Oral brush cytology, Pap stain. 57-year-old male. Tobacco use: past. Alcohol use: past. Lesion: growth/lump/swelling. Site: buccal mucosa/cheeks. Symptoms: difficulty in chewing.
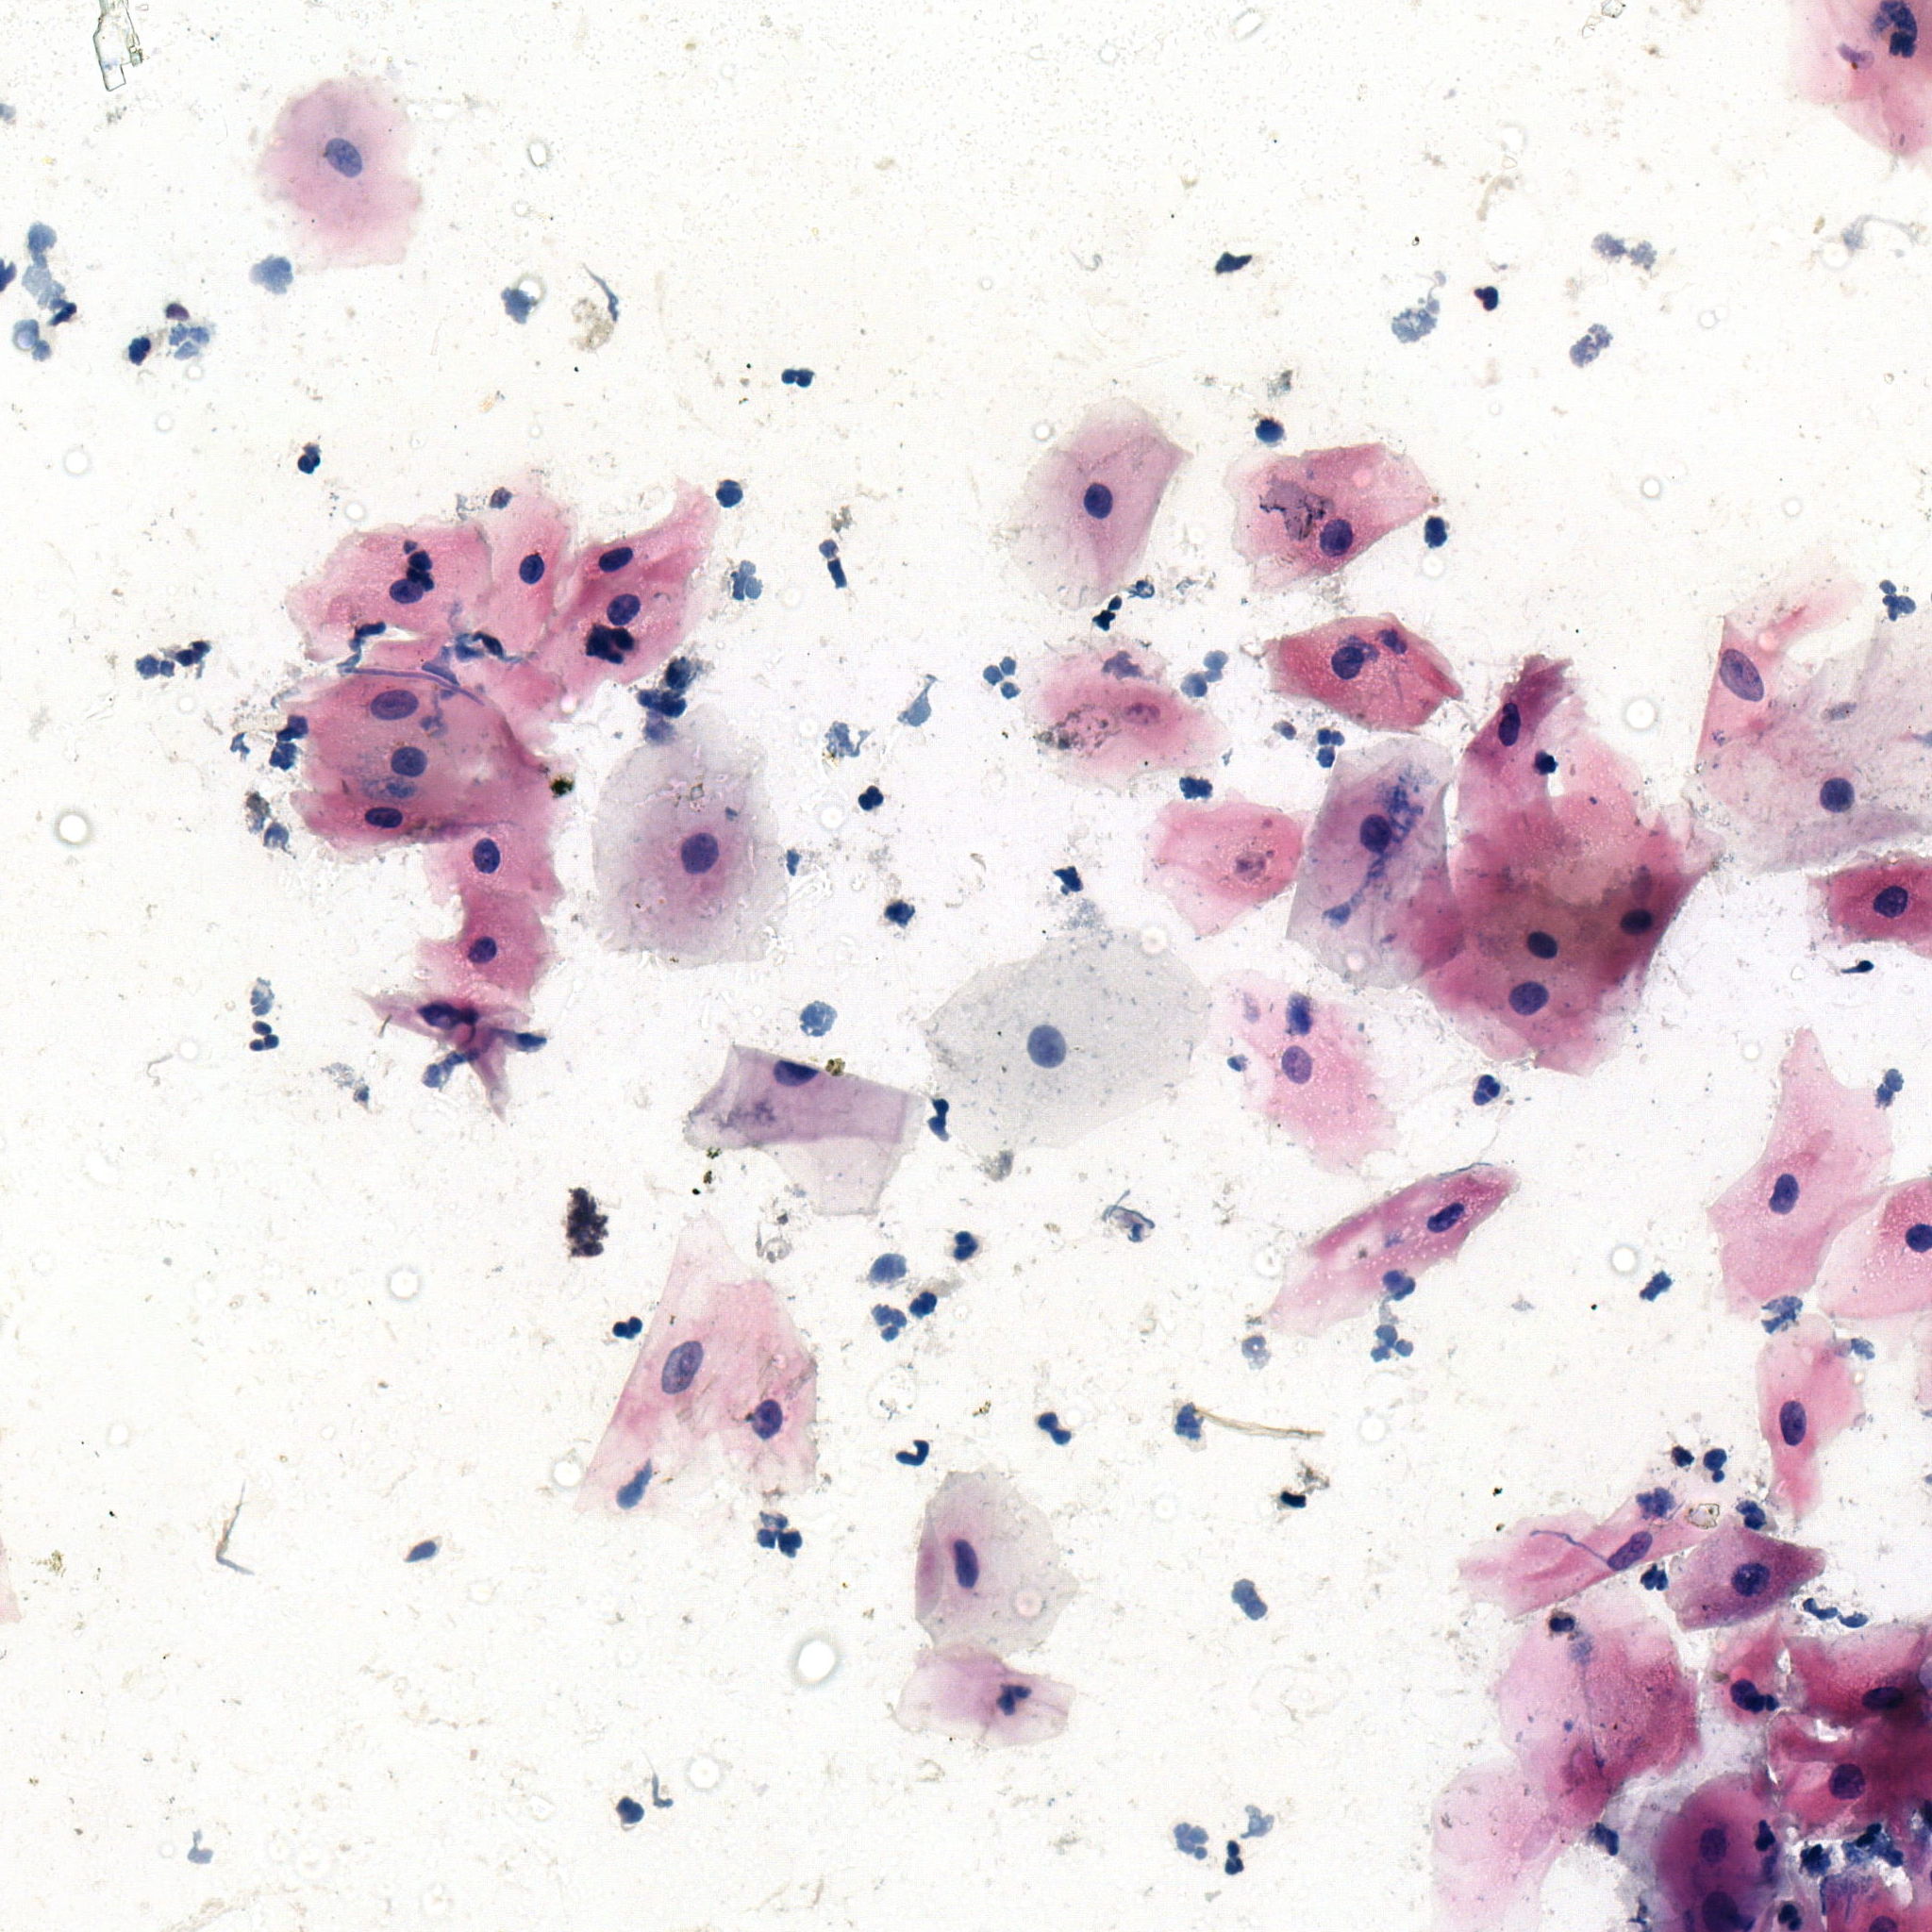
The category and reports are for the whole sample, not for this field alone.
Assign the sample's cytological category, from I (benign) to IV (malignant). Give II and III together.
Category II or III: mild changes up to atypical or suspicious cells, not definitely malignant.
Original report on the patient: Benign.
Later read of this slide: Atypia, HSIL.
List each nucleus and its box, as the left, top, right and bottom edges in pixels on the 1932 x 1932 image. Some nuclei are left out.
Nuclei: left=1895, top=8, right=1915, bottom=42; left=322, top=138, right=362, bottom=176; left=1083, top=483, right=1112, bottom=519; left=1319, top=518, right=1354, bottom=557; left=598, top=547, right=633, bottom=571; left=519, top=552, right=544, bottom=584; left=389, top=578, right=424, bottom=603; left=608, top=595, right=640, bottom=625; left=1331, top=645, right=1364, bottom=679; left=1717, top=648, right=1763, bottom=701; left=370, top=690, right=419, bottom=720; left=1498, top=703, right=1521, bottom=745; left=391, top=746, right=426, bottom=776; left=1820, top=777, right=1855, bottom=811; left=364, top=807, right=403, bottom=827; left=1359, top=814, right=1391, bottom=853; left=679, top=832, right=718, bottom=874; left=472, top=838, right=500, bottom=873; left=1873, top=886, right=1908, bottom=917; left=1621, top=909, right=1653, bottom=936; left=1528, top=932, right=1557, bottom=958; left=467, top=936, right=497, bottom=963; left=1509, top=983, right=1550, bottom=1017; left=1026, top=1024, right=1067, bottom=1068; left=1281, top=1045, right=1312, bottom=1083; left=774, top=1060, right=816, bottom=1085; left=1769, top=1174, right=1799, bottom=1214; left=1426, top=1202, right=1464, bottom=1232; left=1905, top=1224, right=1931, bottom=1251; left=661, top=1341, right=703, bottom=1393; left=751, top=1399, right=782, bottom=1440; left=1779, top=1401, right=1807, bottom=1445; left=1607, top=1531, right=1652, bottom=1572; left=953, top=1539, right=979, bottom=1589; left=1731, top=1562, right=1770, bottom=1596; left=1730, top=1678, right=1764, bottom=1712; left=1861, top=1686, right=1907, bottom=1710; left=1827, top=1762, right=1865, bottom=1799; left=1699, top=1827, right=1729, bottom=1863; left=1701, top=1891, right=1755, bottom=1931; left=1868, top=1915, right=1897, bottom=1931